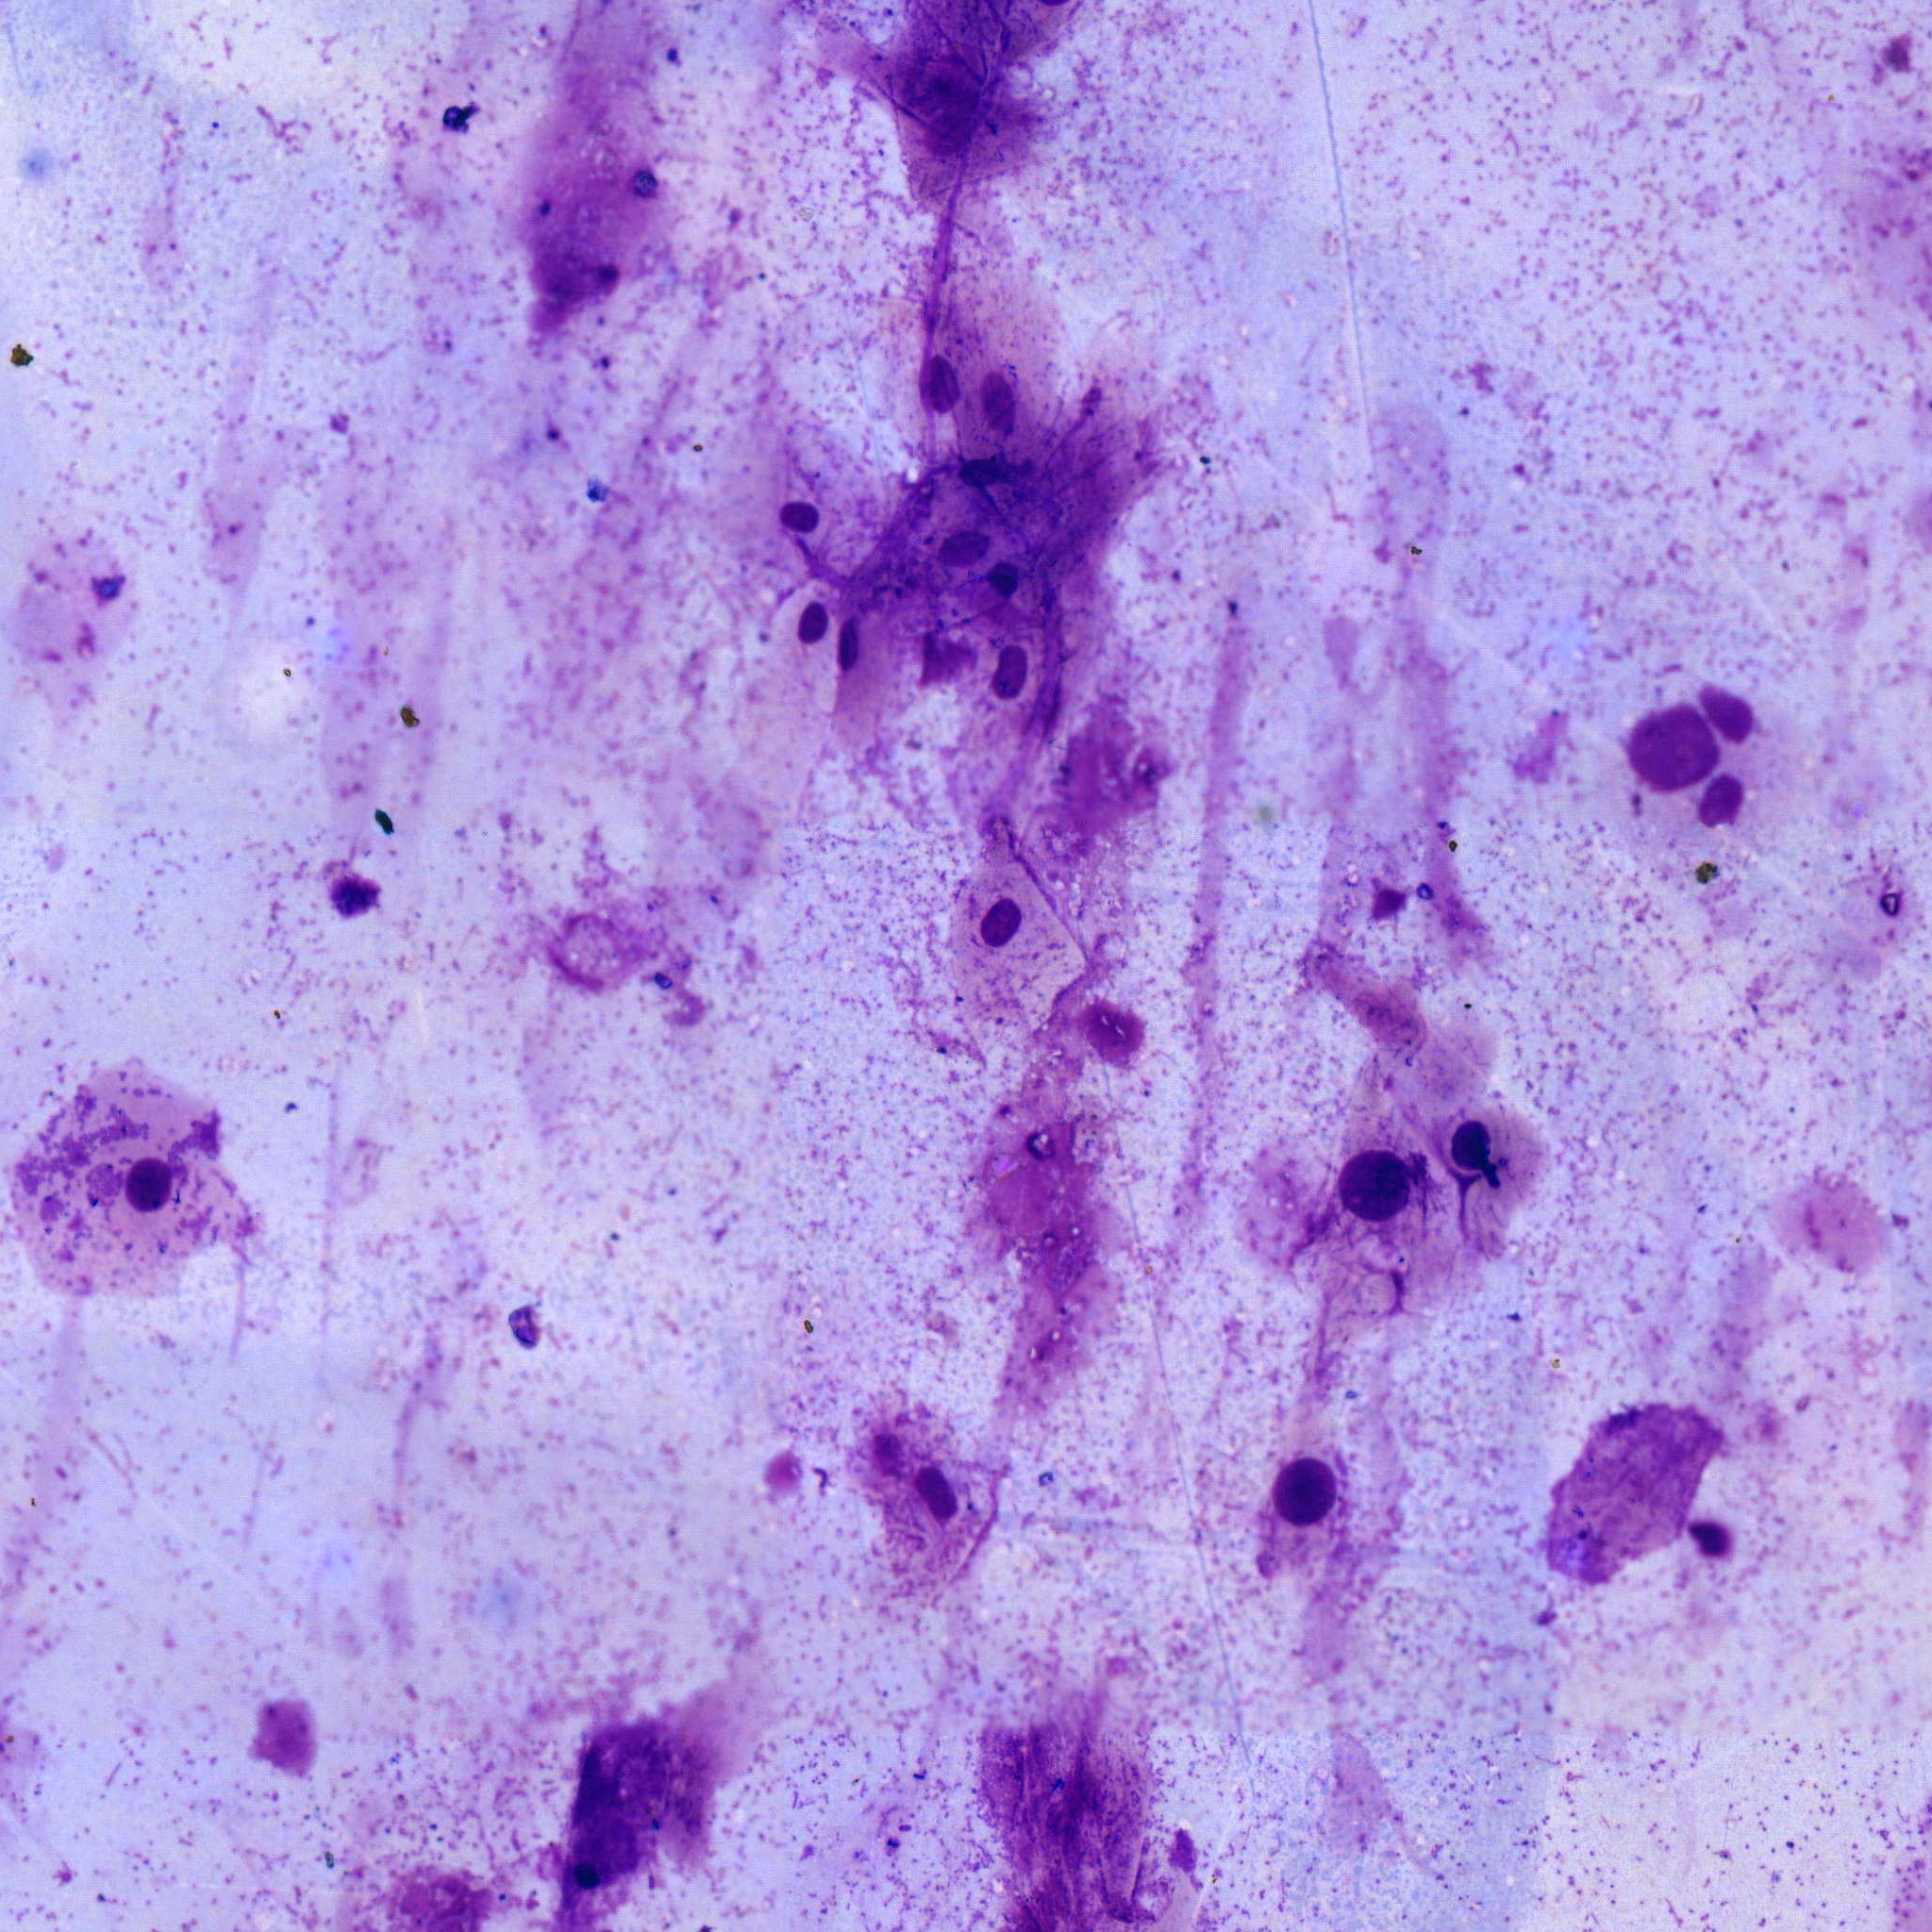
Oral brush cytology, May-Grünwald-Giemsa stain.
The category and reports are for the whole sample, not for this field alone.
Cytological category of the sample: IV of IV, malignant cells with marked atypia.
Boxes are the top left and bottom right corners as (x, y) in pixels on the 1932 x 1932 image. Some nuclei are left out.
Nuclei: (924, 112), (972, 158); (930, 357), (958, 411); (977, 371), (1016, 434); (959, 460), (999, 486); (777, 502), (819, 532); (941, 531), (989, 564); (988, 562), (1017, 595); (797, 601), (827, 644); (991, 648), (1026, 699); (980, 898), (1021, 947); (1452, 1122), (1490, 1168); (124, 1158), (172, 1211); (1338, 1150), (1411, 1221); (1271, 1457), (1336, 1524); (914, 1468), (957, 1519)
Patient's initial cytology report: Squamous cell carcinoma.
Review of this slide: Atypical cells; SCC.